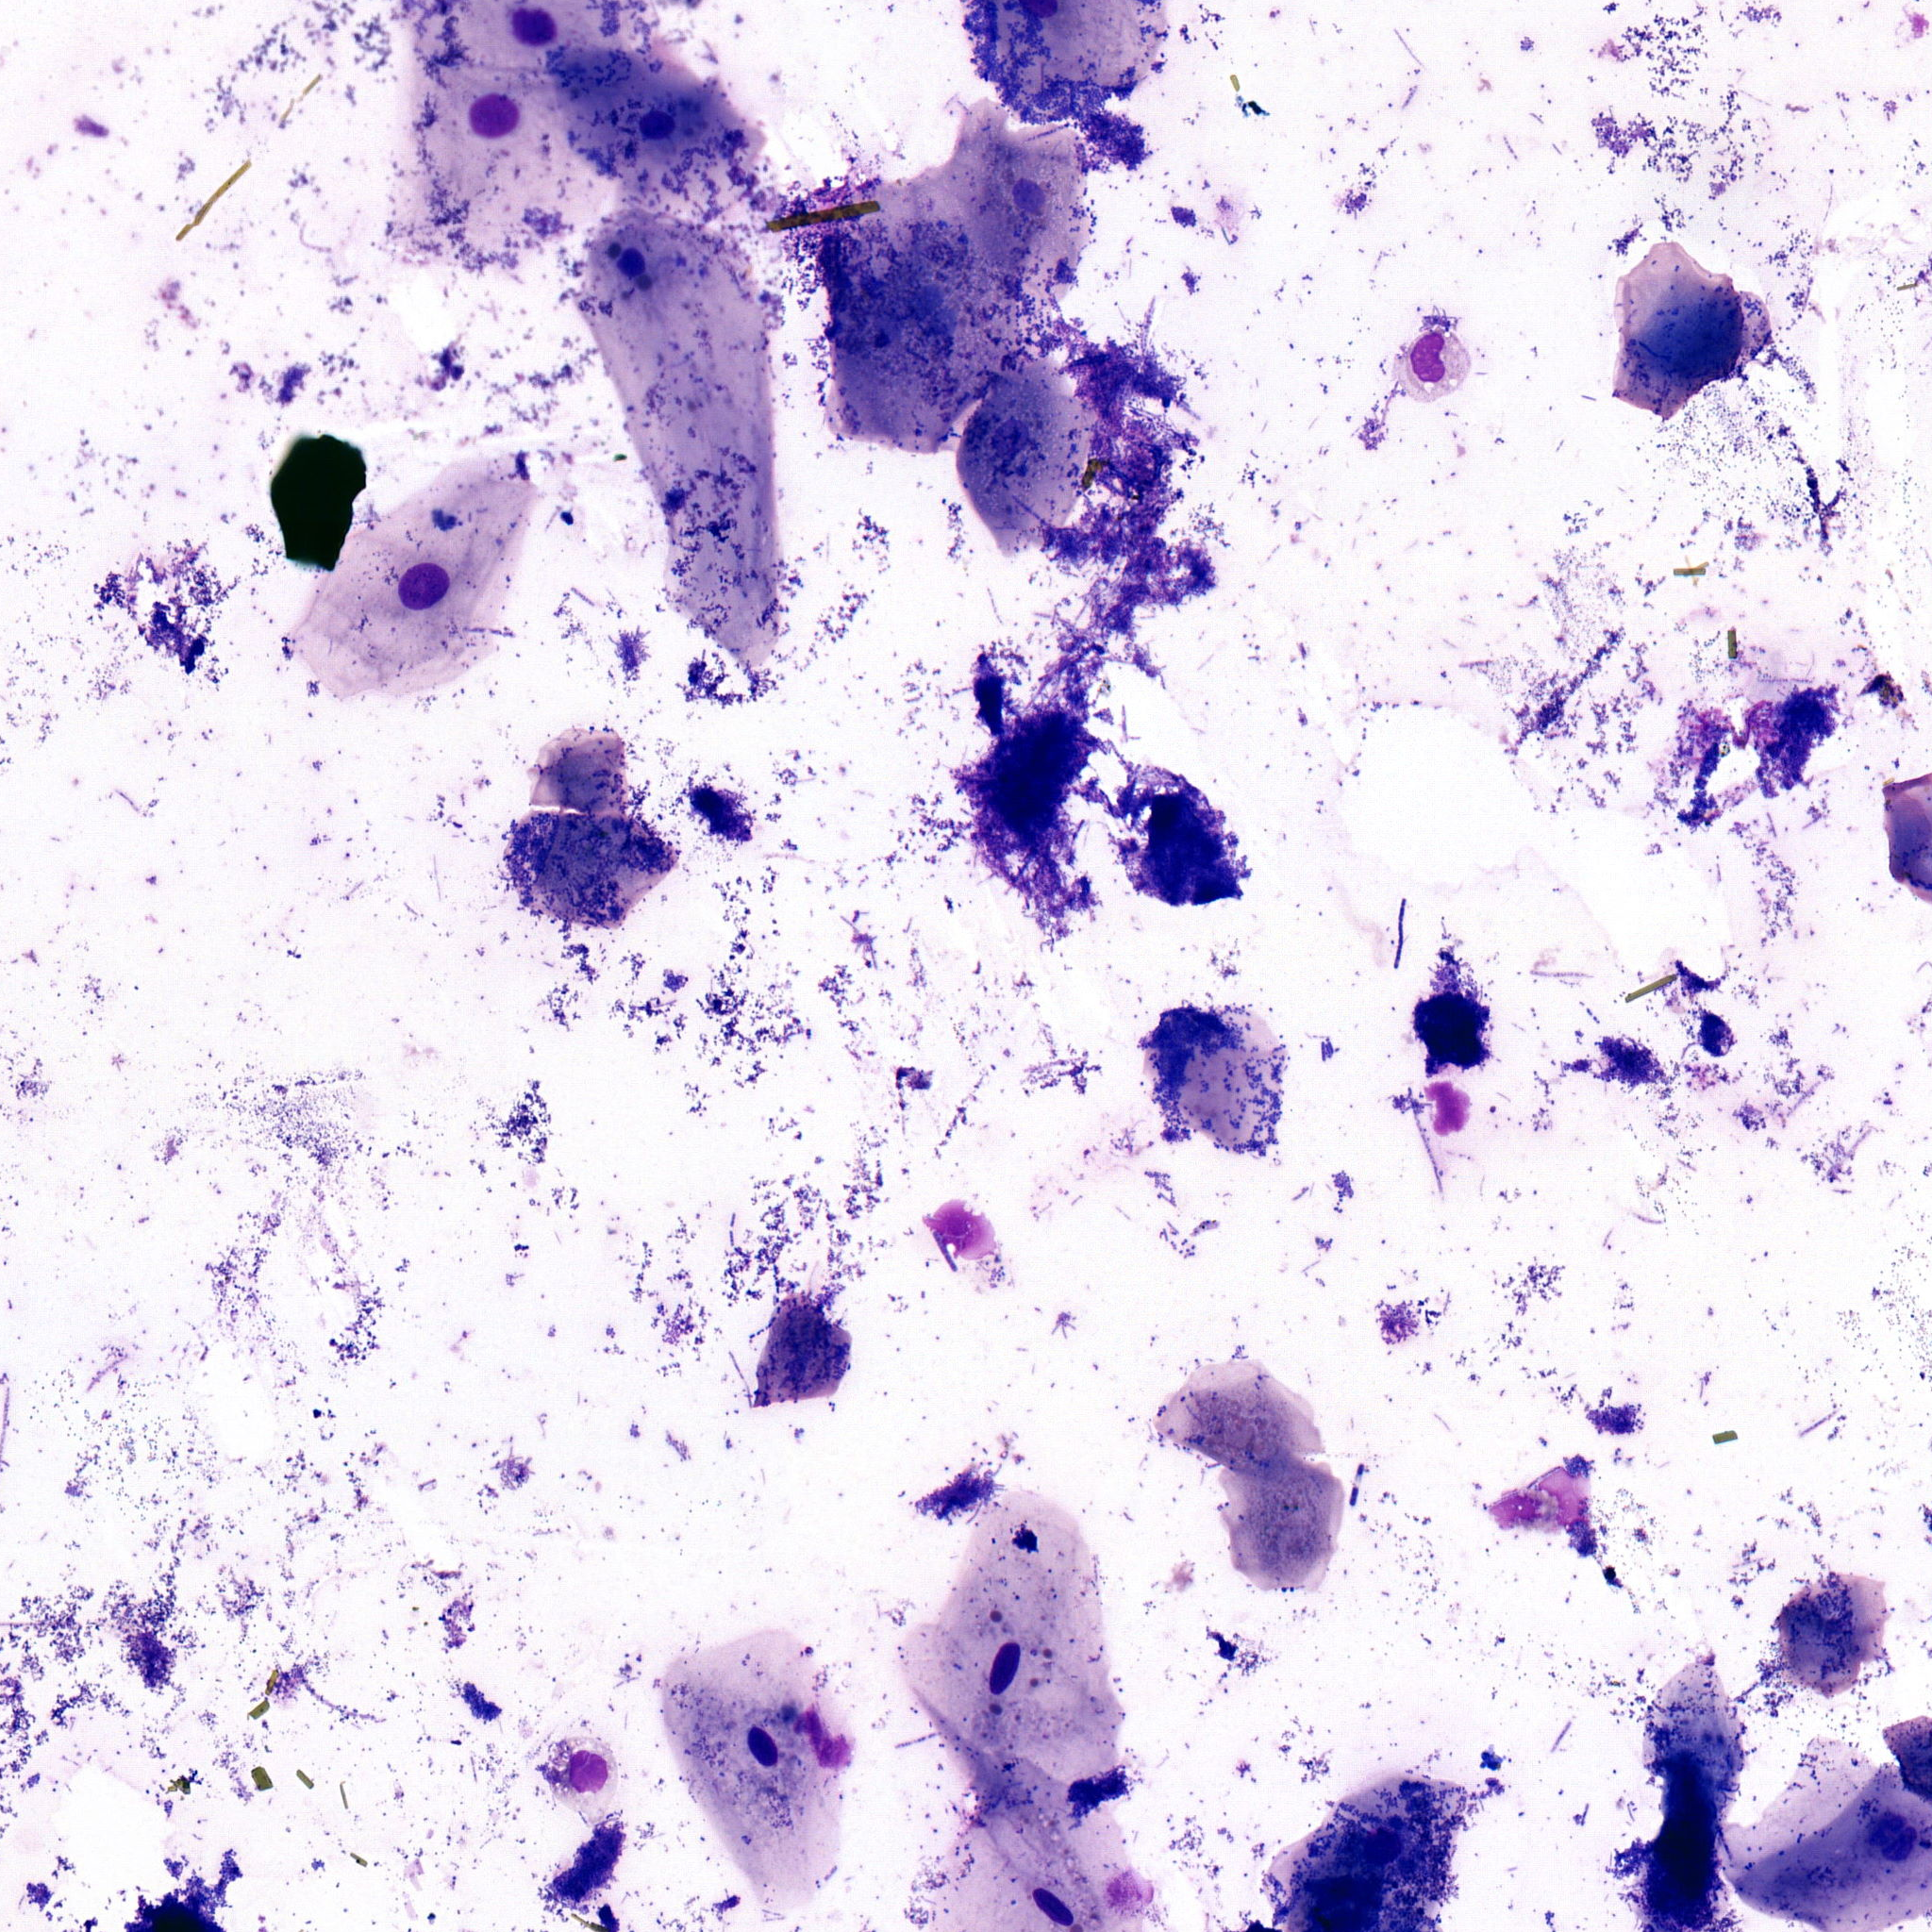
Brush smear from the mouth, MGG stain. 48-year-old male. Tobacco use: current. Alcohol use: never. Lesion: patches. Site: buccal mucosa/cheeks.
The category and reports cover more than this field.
Cytological category of the sample: I of IV, normal or benign squamous epithelial cells, no cytological atypia.
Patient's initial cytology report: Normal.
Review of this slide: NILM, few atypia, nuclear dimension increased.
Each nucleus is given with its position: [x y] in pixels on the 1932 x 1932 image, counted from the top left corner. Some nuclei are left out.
Nuclei: [533 25]; [493 116]; [657 124]; [1028 197]; [1011 438]; [424 585]; [1004 1667]; [762 1747]; [1386 1846]; [1053 1908]